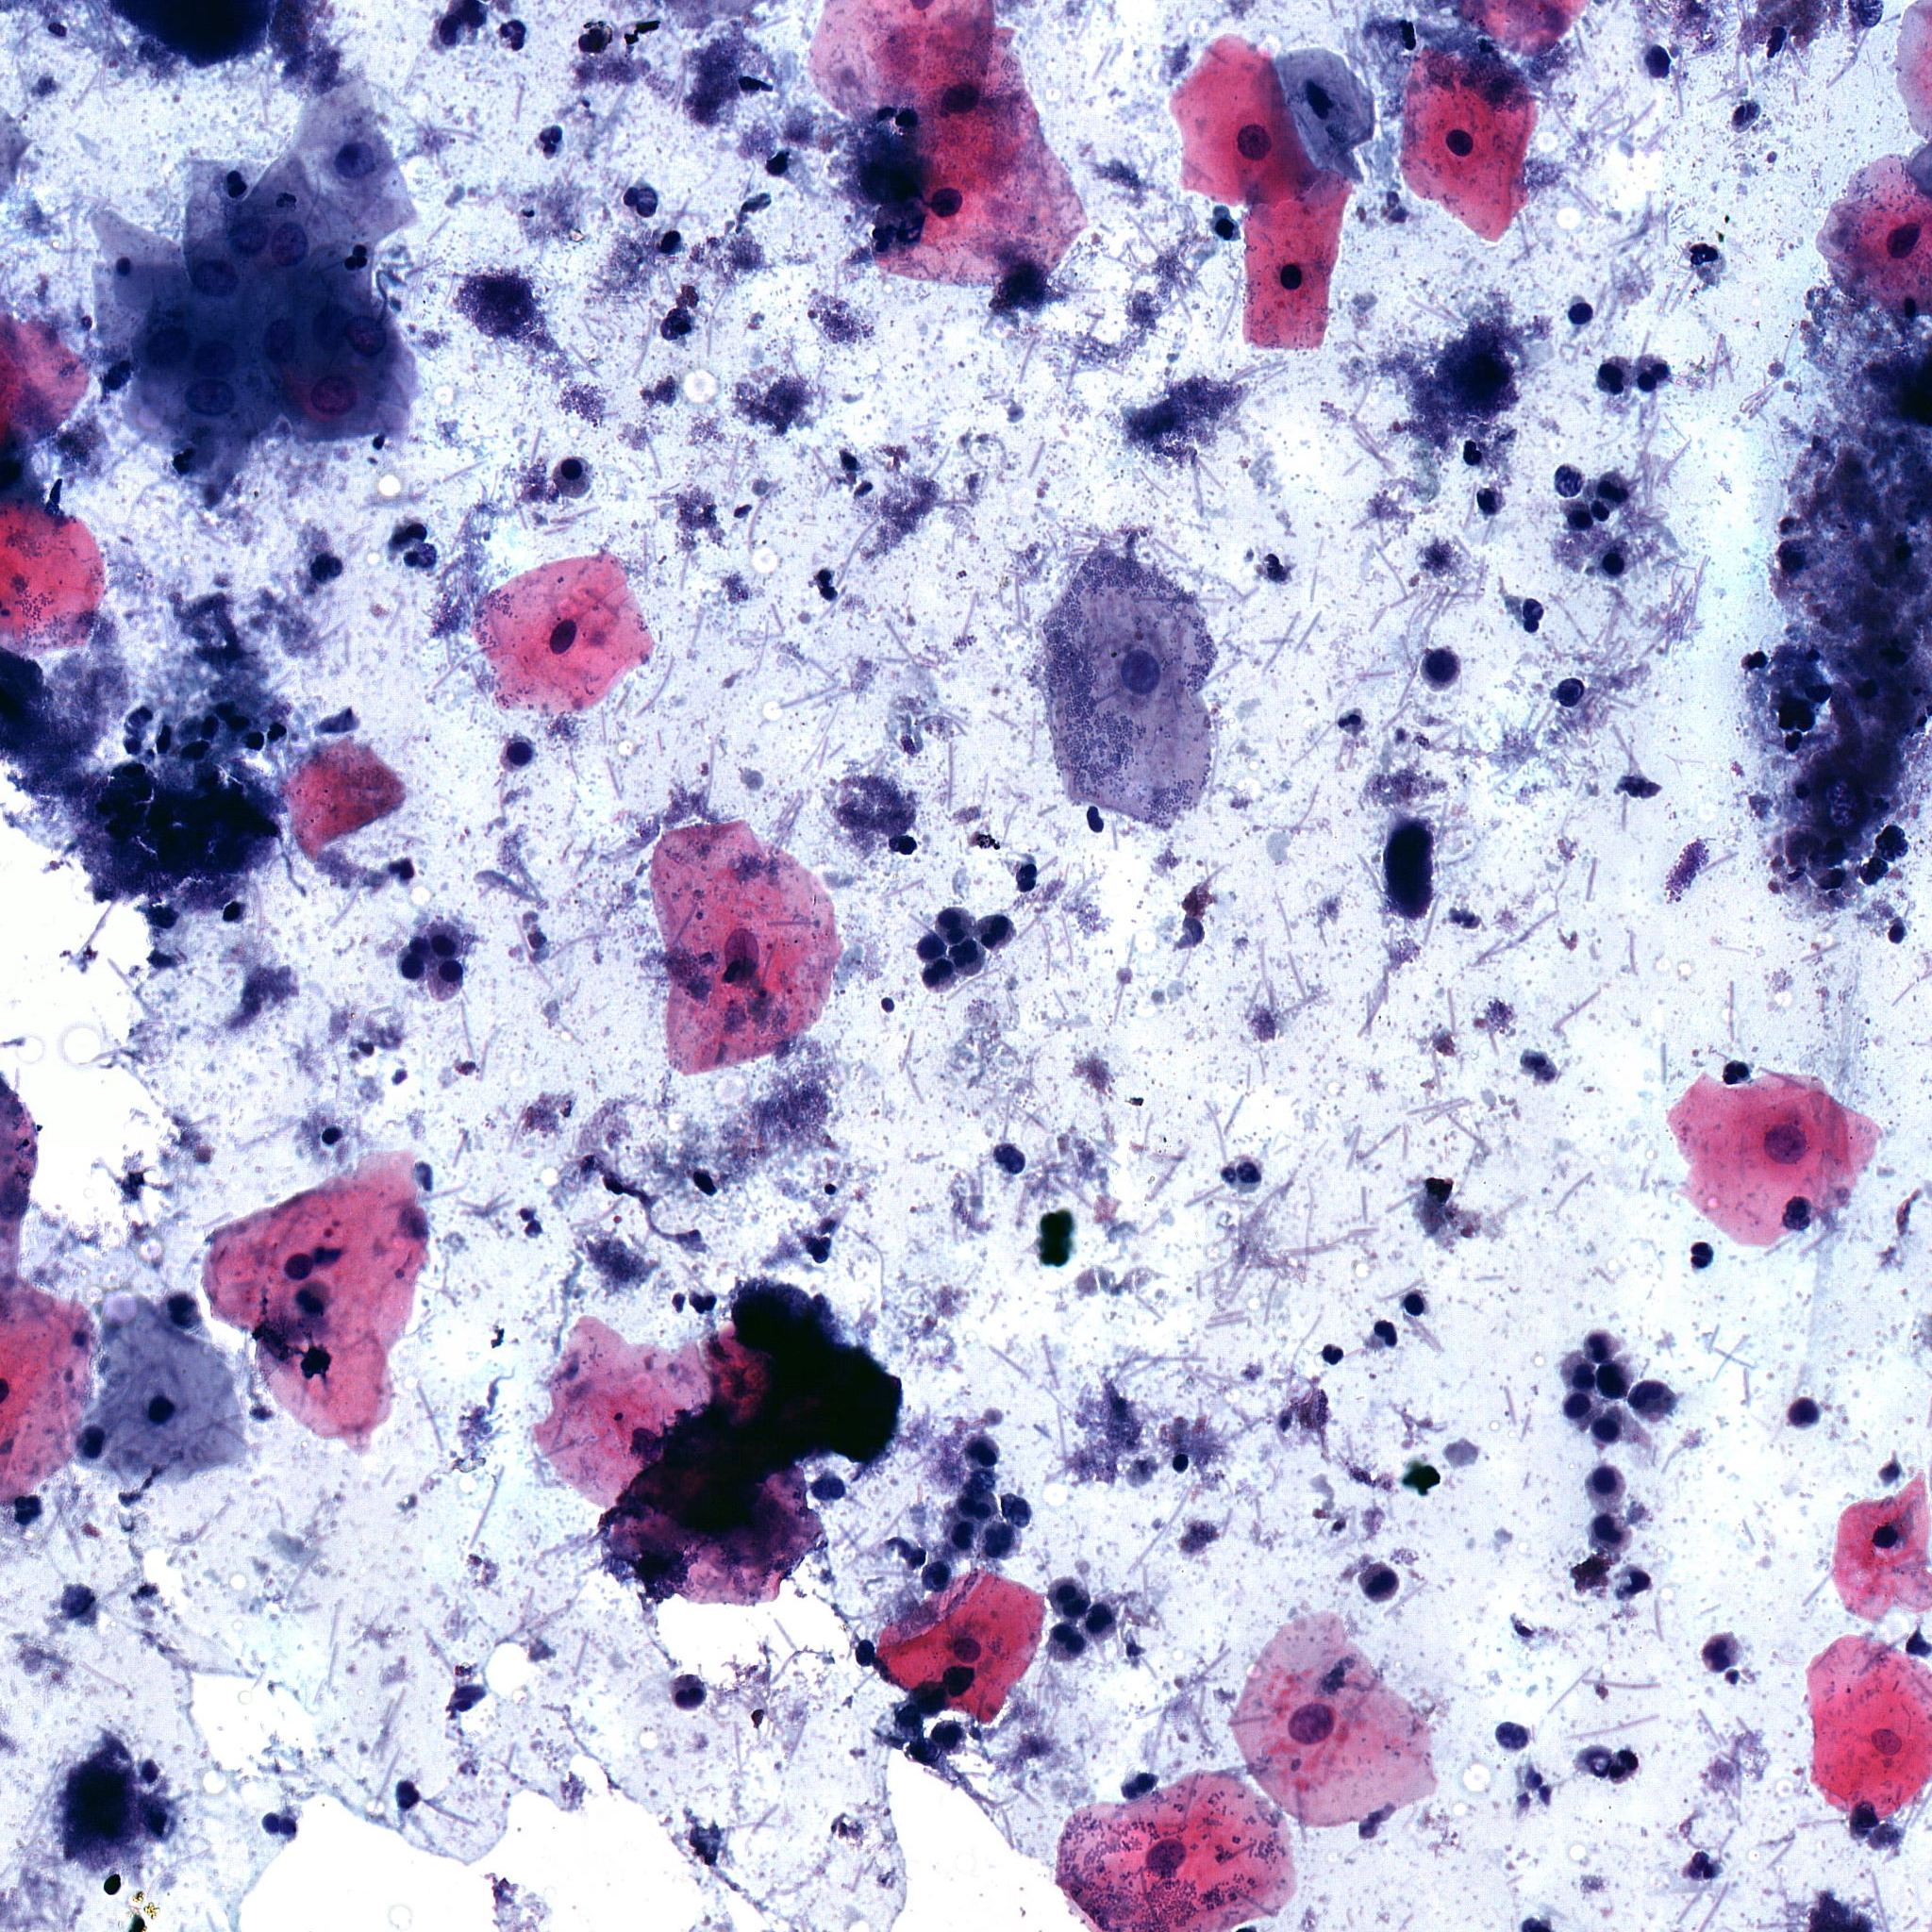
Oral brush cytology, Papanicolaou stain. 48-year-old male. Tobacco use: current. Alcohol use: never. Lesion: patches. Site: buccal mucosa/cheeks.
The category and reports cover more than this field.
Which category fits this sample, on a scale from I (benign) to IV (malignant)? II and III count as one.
Category I: normal or benign squamous epithelial cells, no cytological atypia.
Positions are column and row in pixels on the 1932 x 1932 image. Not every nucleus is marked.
Nuclei: column 960, row 99; column 1254, row 142; column 1460, row 142; column 354, row 161; column 946, row 202; column 250, row 236; column 1903, row 241; column 290, row 244; column 216, row 277; column 1291, row 277; column 331, row 326; column 367, row 337; column 279, row 343; column 168, row 346; column 216, row 361; column 334, row 395; column 210, row 398; column 563, row 637; column 1141, row 673; column 742, row 955; column 1786, row 1145; column 299, row 1267; column 313, row 1298; column 161, row 1410; column 646, row 1444; column 1884, row 1536; column 967, row 1650; column 1313, row 1724; column 1886, row 1742; column 1165, row 1857
First report, for the patient: Normal.
Second report, for this slide: NILM.